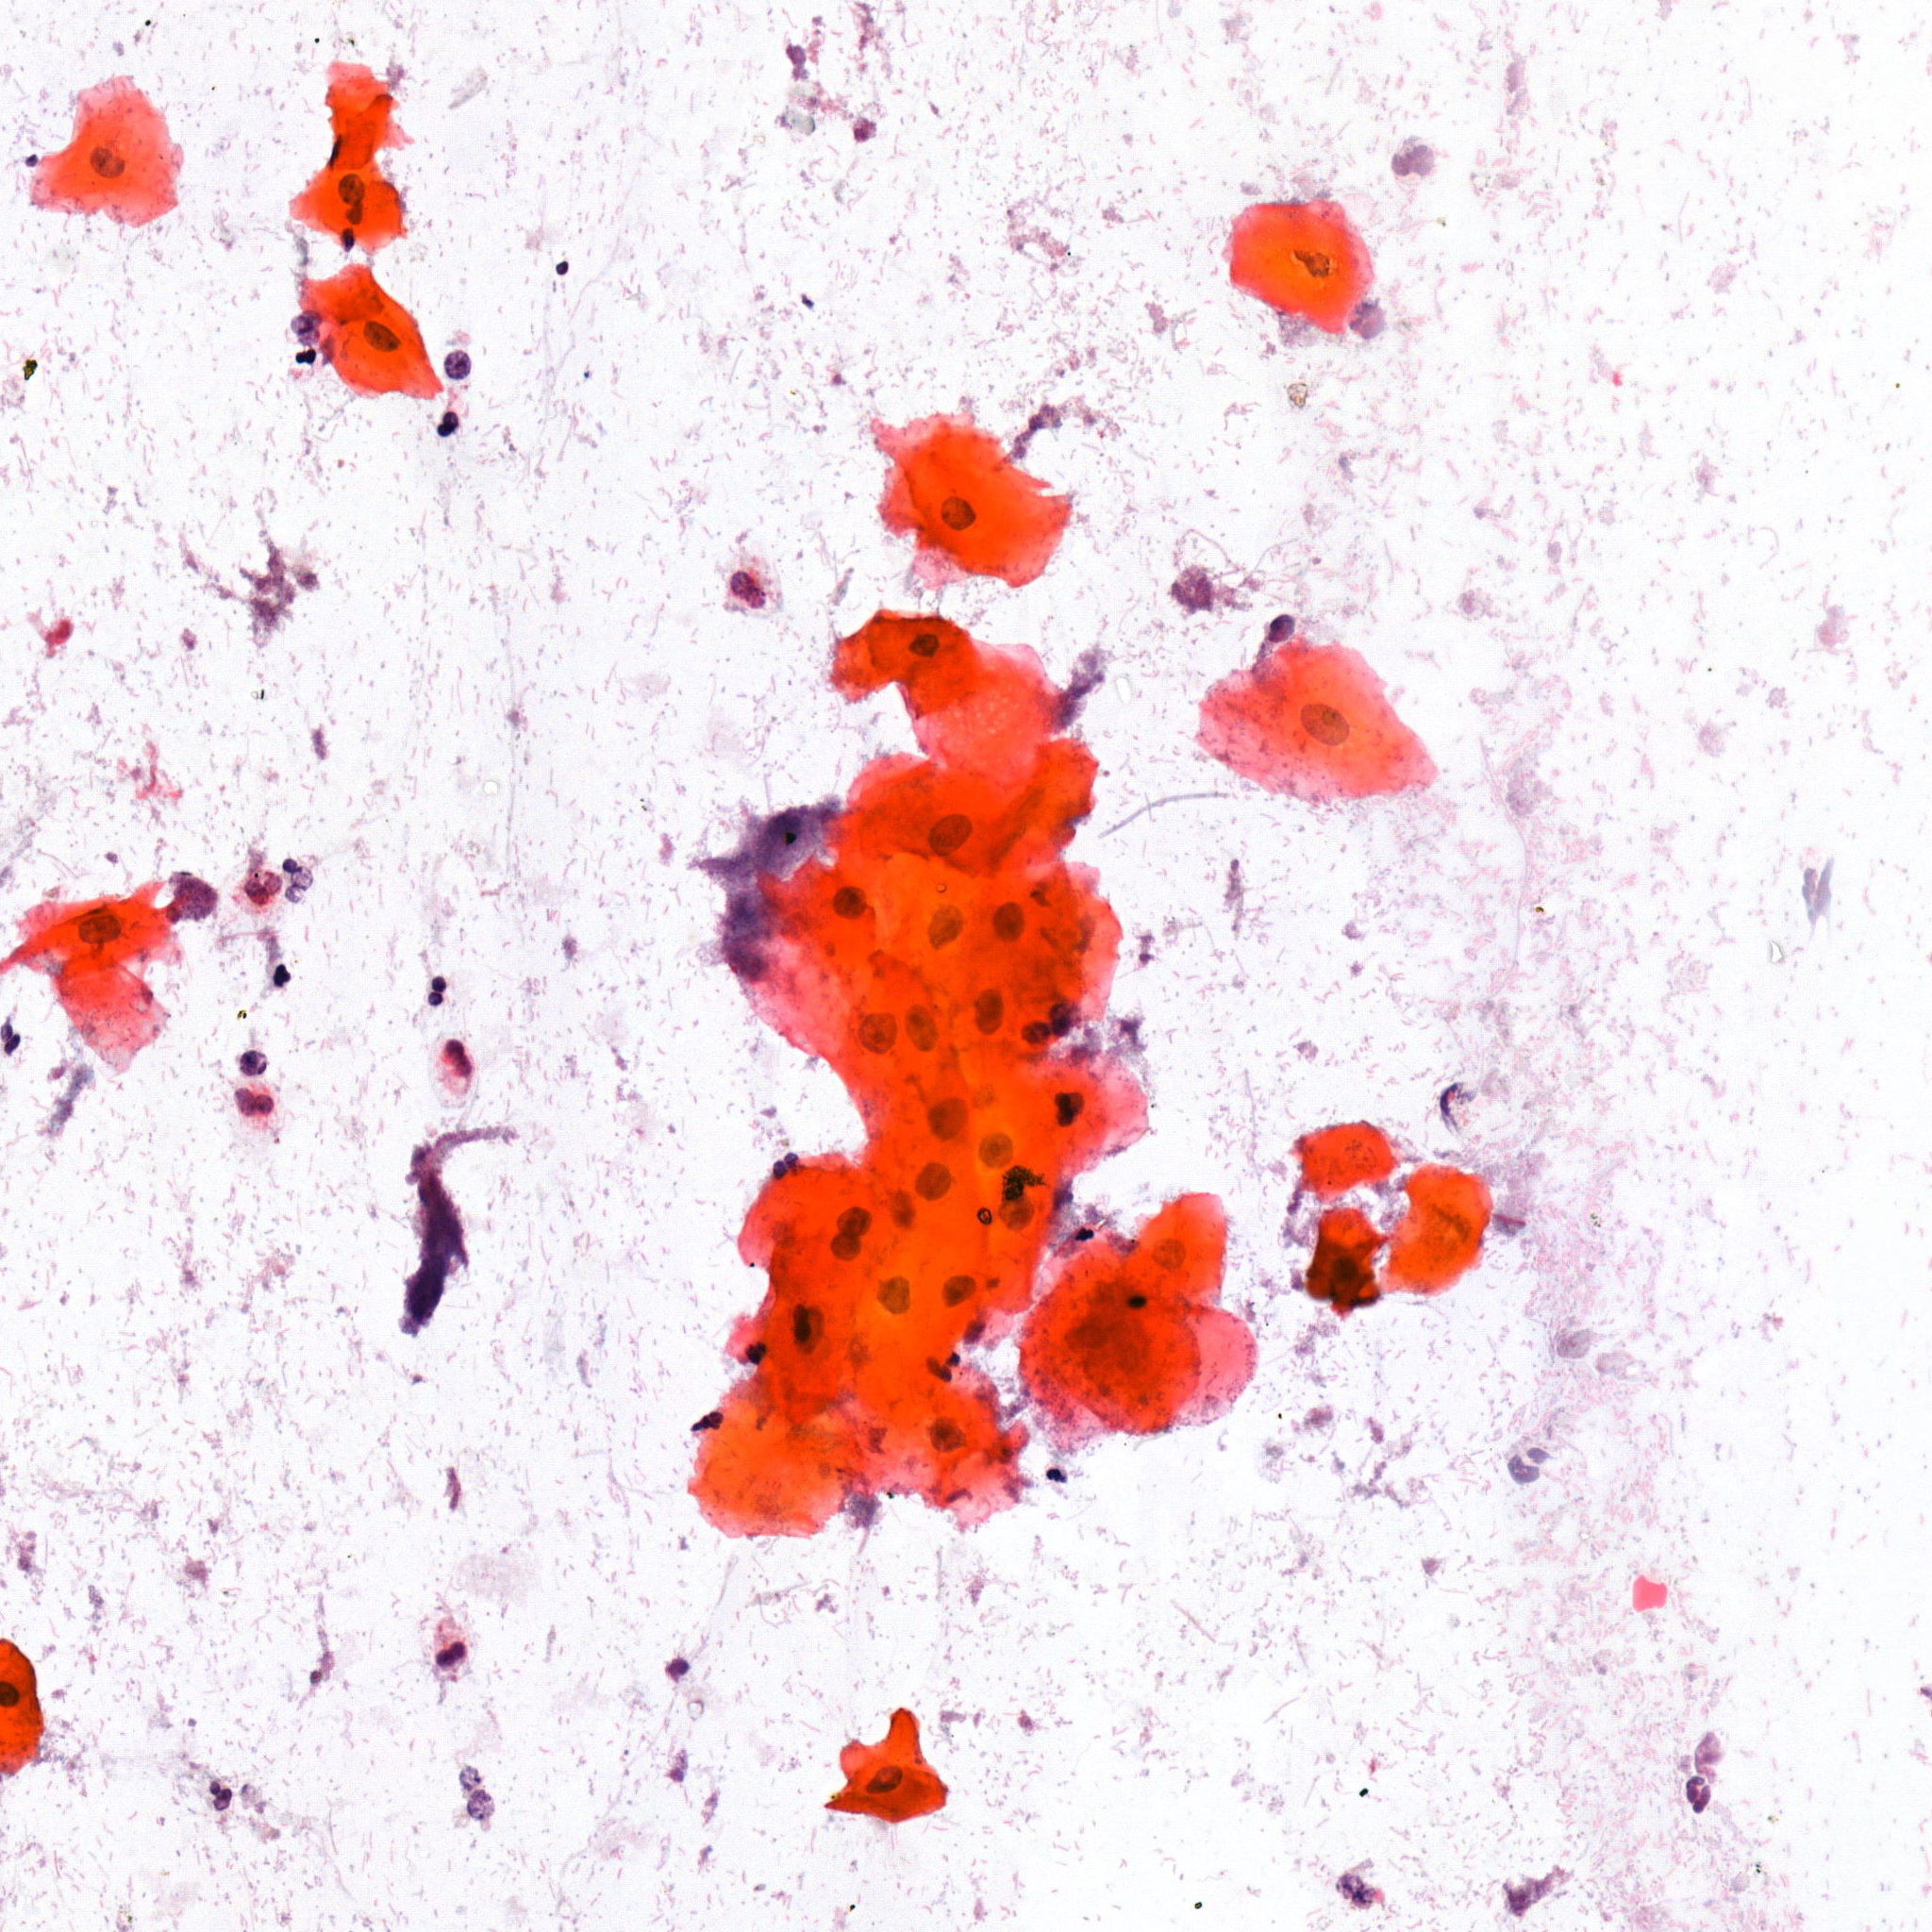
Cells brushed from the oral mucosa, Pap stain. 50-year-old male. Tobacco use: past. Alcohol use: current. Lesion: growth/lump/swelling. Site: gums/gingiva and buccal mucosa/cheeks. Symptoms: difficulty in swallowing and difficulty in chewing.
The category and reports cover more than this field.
Cytological category of the sample: I of IV, benign squamous cells without atypia.
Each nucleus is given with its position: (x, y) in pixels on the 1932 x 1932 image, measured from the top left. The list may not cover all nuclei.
Nuclei: (107, 162); (352, 190); (1313, 264); (382, 337); (958, 515); (925, 645); (1325, 724); (951, 836); (849, 903); (1009, 922); (946, 927); (100, 930); (988, 1012); (921, 1028); (876, 1033); (945, 1121); (995, 1151); (933, 1182); (902, 1209); (1016, 1213); (854, 1221); (846, 1248); (1169, 1254); (1345, 1269); (958, 1291); (894, 1296); (808, 1329); (1088, 1337); (948, 1435); (10, 1694); (885, 1780)
Patient's initial cytology report: Focal dense lymphocytic infiltrate with fibrosis.
Review of this slide: Normal, cluster.